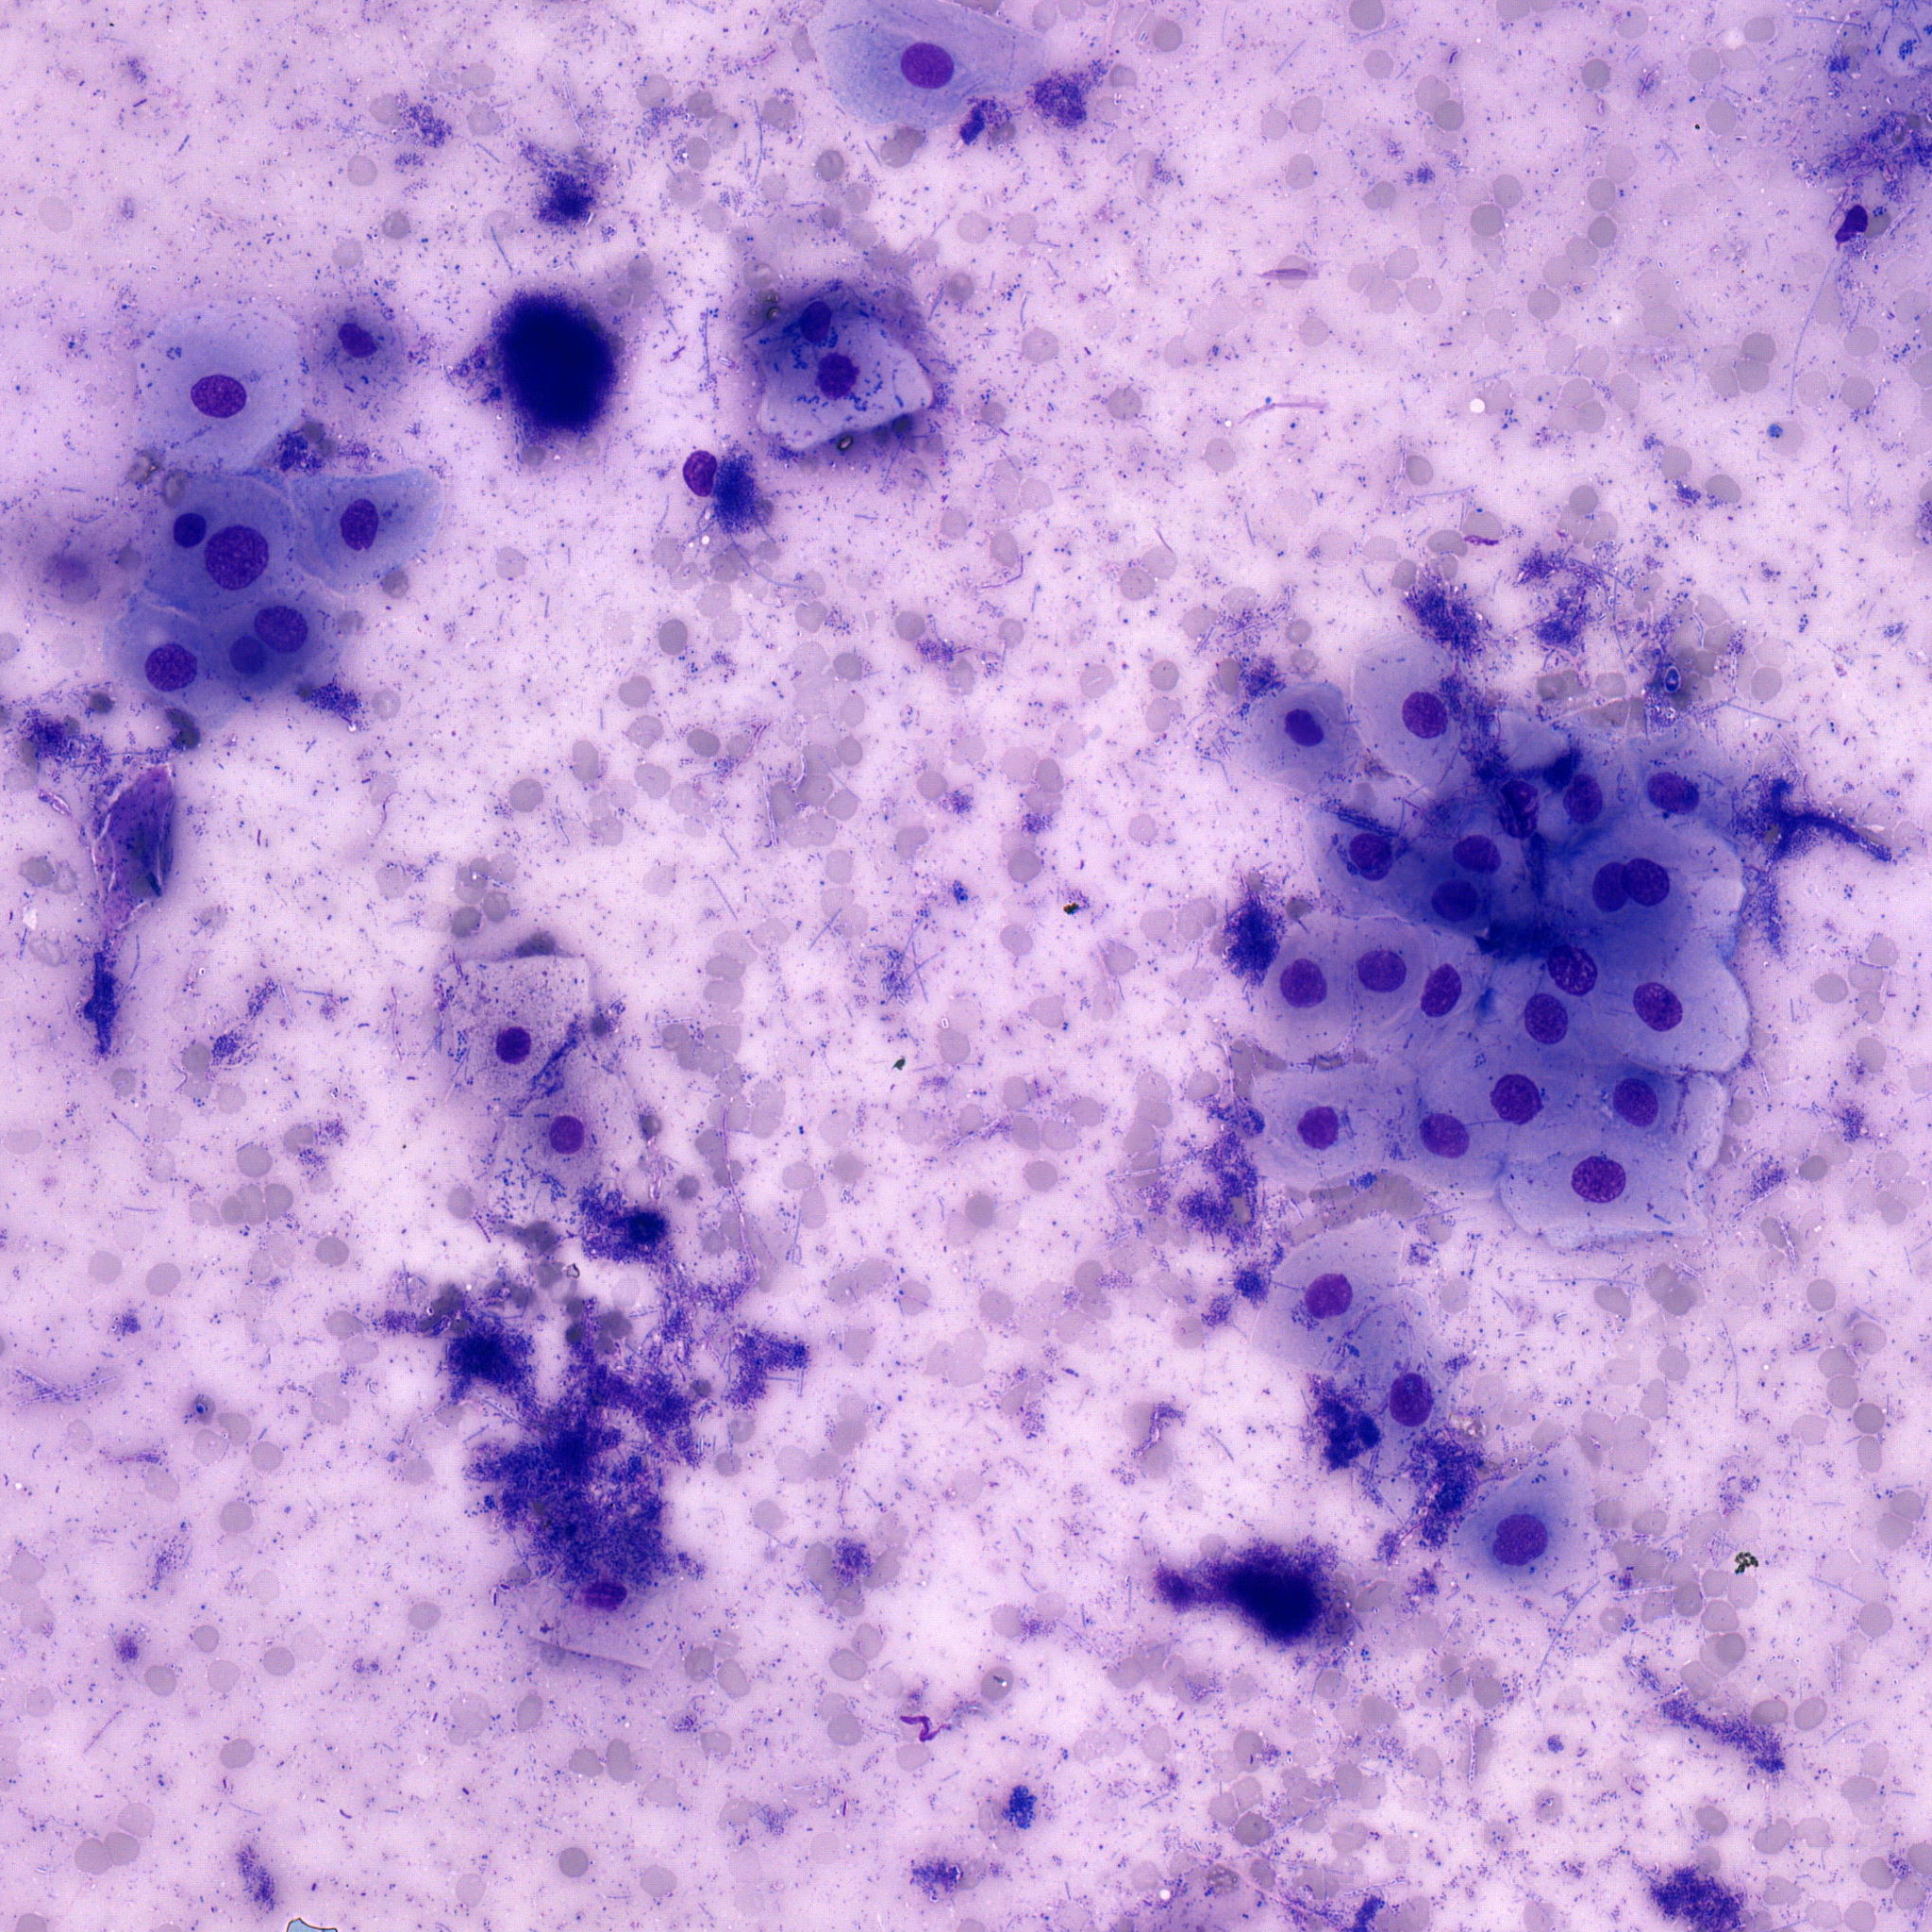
Brush smear from the mouth, May-Grünwald-Giemsa stain.
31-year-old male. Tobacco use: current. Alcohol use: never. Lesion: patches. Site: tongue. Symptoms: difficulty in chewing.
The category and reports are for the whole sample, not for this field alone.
Sample category I (scale I to IV): normal or benign squamous epithelial cells, no cytological atypia.
Original report on the patient: Normal.
Later read of this slide: NILM (glandular cells).
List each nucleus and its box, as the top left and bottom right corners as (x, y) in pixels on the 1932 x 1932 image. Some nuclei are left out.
Nuclei: (899, 42), (953, 88); (815, 351), (857, 398); (189, 374), (245, 417); (338, 498), (378, 549); (201, 525), (267, 590); (252, 605), (308, 651); (227, 635), (266, 674); (143, 641), (195, 690); (1400, 690), (1448, 738); (1281, 708), (1323, 746); (1646, 771), (1698, 813); (1560, 774), (1602, 824); (1452, 836), (1497, 872); (1343, 830), (1392, 879); (1619, 858), (1670, 905); (1592, 863), (1624, 911); (1428, 878), (1482, 924); (1544, 942), (1595, 993); (1356, 948), (1406, 990); (1278, 958), (1325, 1007); (1421, 963), (1460, 1014); (1632, 981), (1682, 1029); (1523, 991), (1566, 1043); (494, 1025), (530, 1062); (1490, 1073), (1541, 1124); (1610, 1074), (1656, 1127); (1296, 1106), (1341, 1148); (547, 1114), (583, 1152); (1419, 1112), (1466, 1157); (1569, 1154), (1624, 1202); (1300, 1273), (1351, 1324); (1388, 1372), (1432, 1426); (1491, 1513), (1547, 1565)